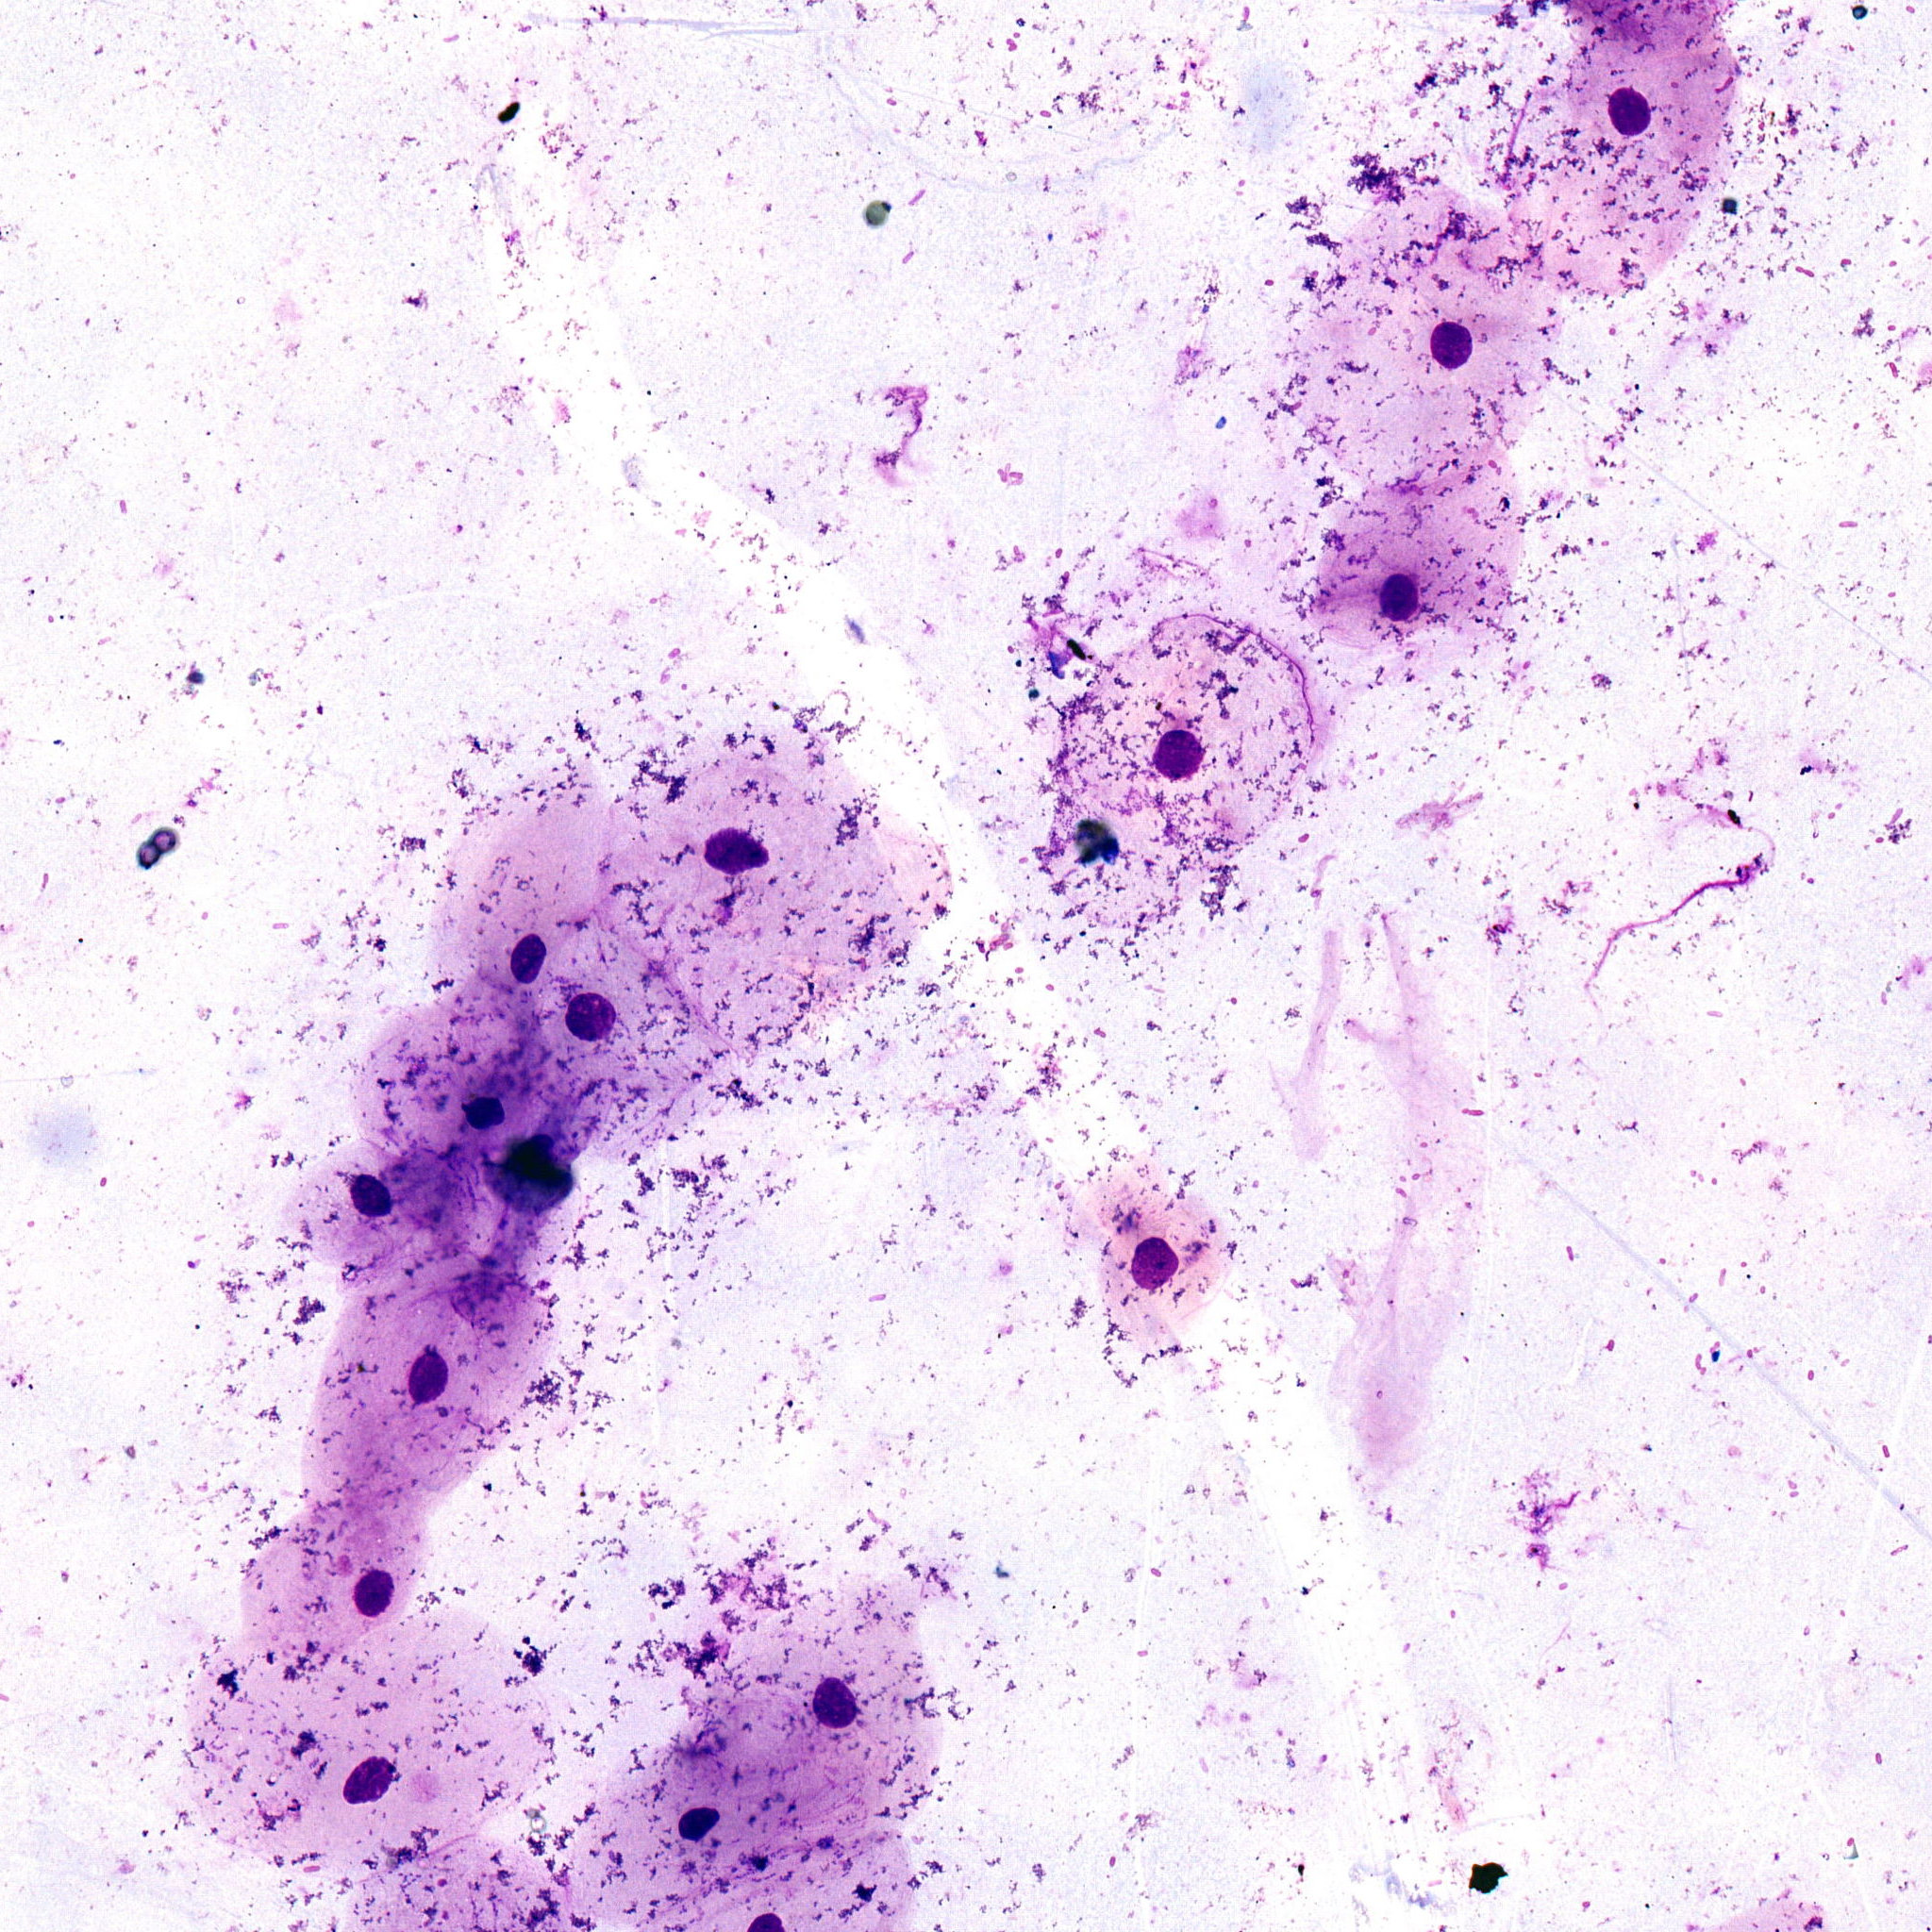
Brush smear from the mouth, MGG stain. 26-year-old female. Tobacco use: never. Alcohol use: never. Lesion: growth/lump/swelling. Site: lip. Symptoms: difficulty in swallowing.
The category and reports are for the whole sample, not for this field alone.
The sample was graded category I on a scale from I to IV: benign squamous cells without atypia.
First report, for the patient: Mucous extravasation cyst.
Second report, for this slide: Normal.
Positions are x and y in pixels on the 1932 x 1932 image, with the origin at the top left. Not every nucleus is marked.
Nuclei: x=1630, y=111; x=1450, y=346; x=1398, y=597; x=1179, y=755; x=737, y=849; x=528, y=959; x=591, y=1016; x=485, y=1114; x=371, y=1196; x=1155, y=1263; x=428, y=1377; x=373, y=1594; x=834, y=1703; x=372, y=1779; x=699, y=1824; x=766, y=1922